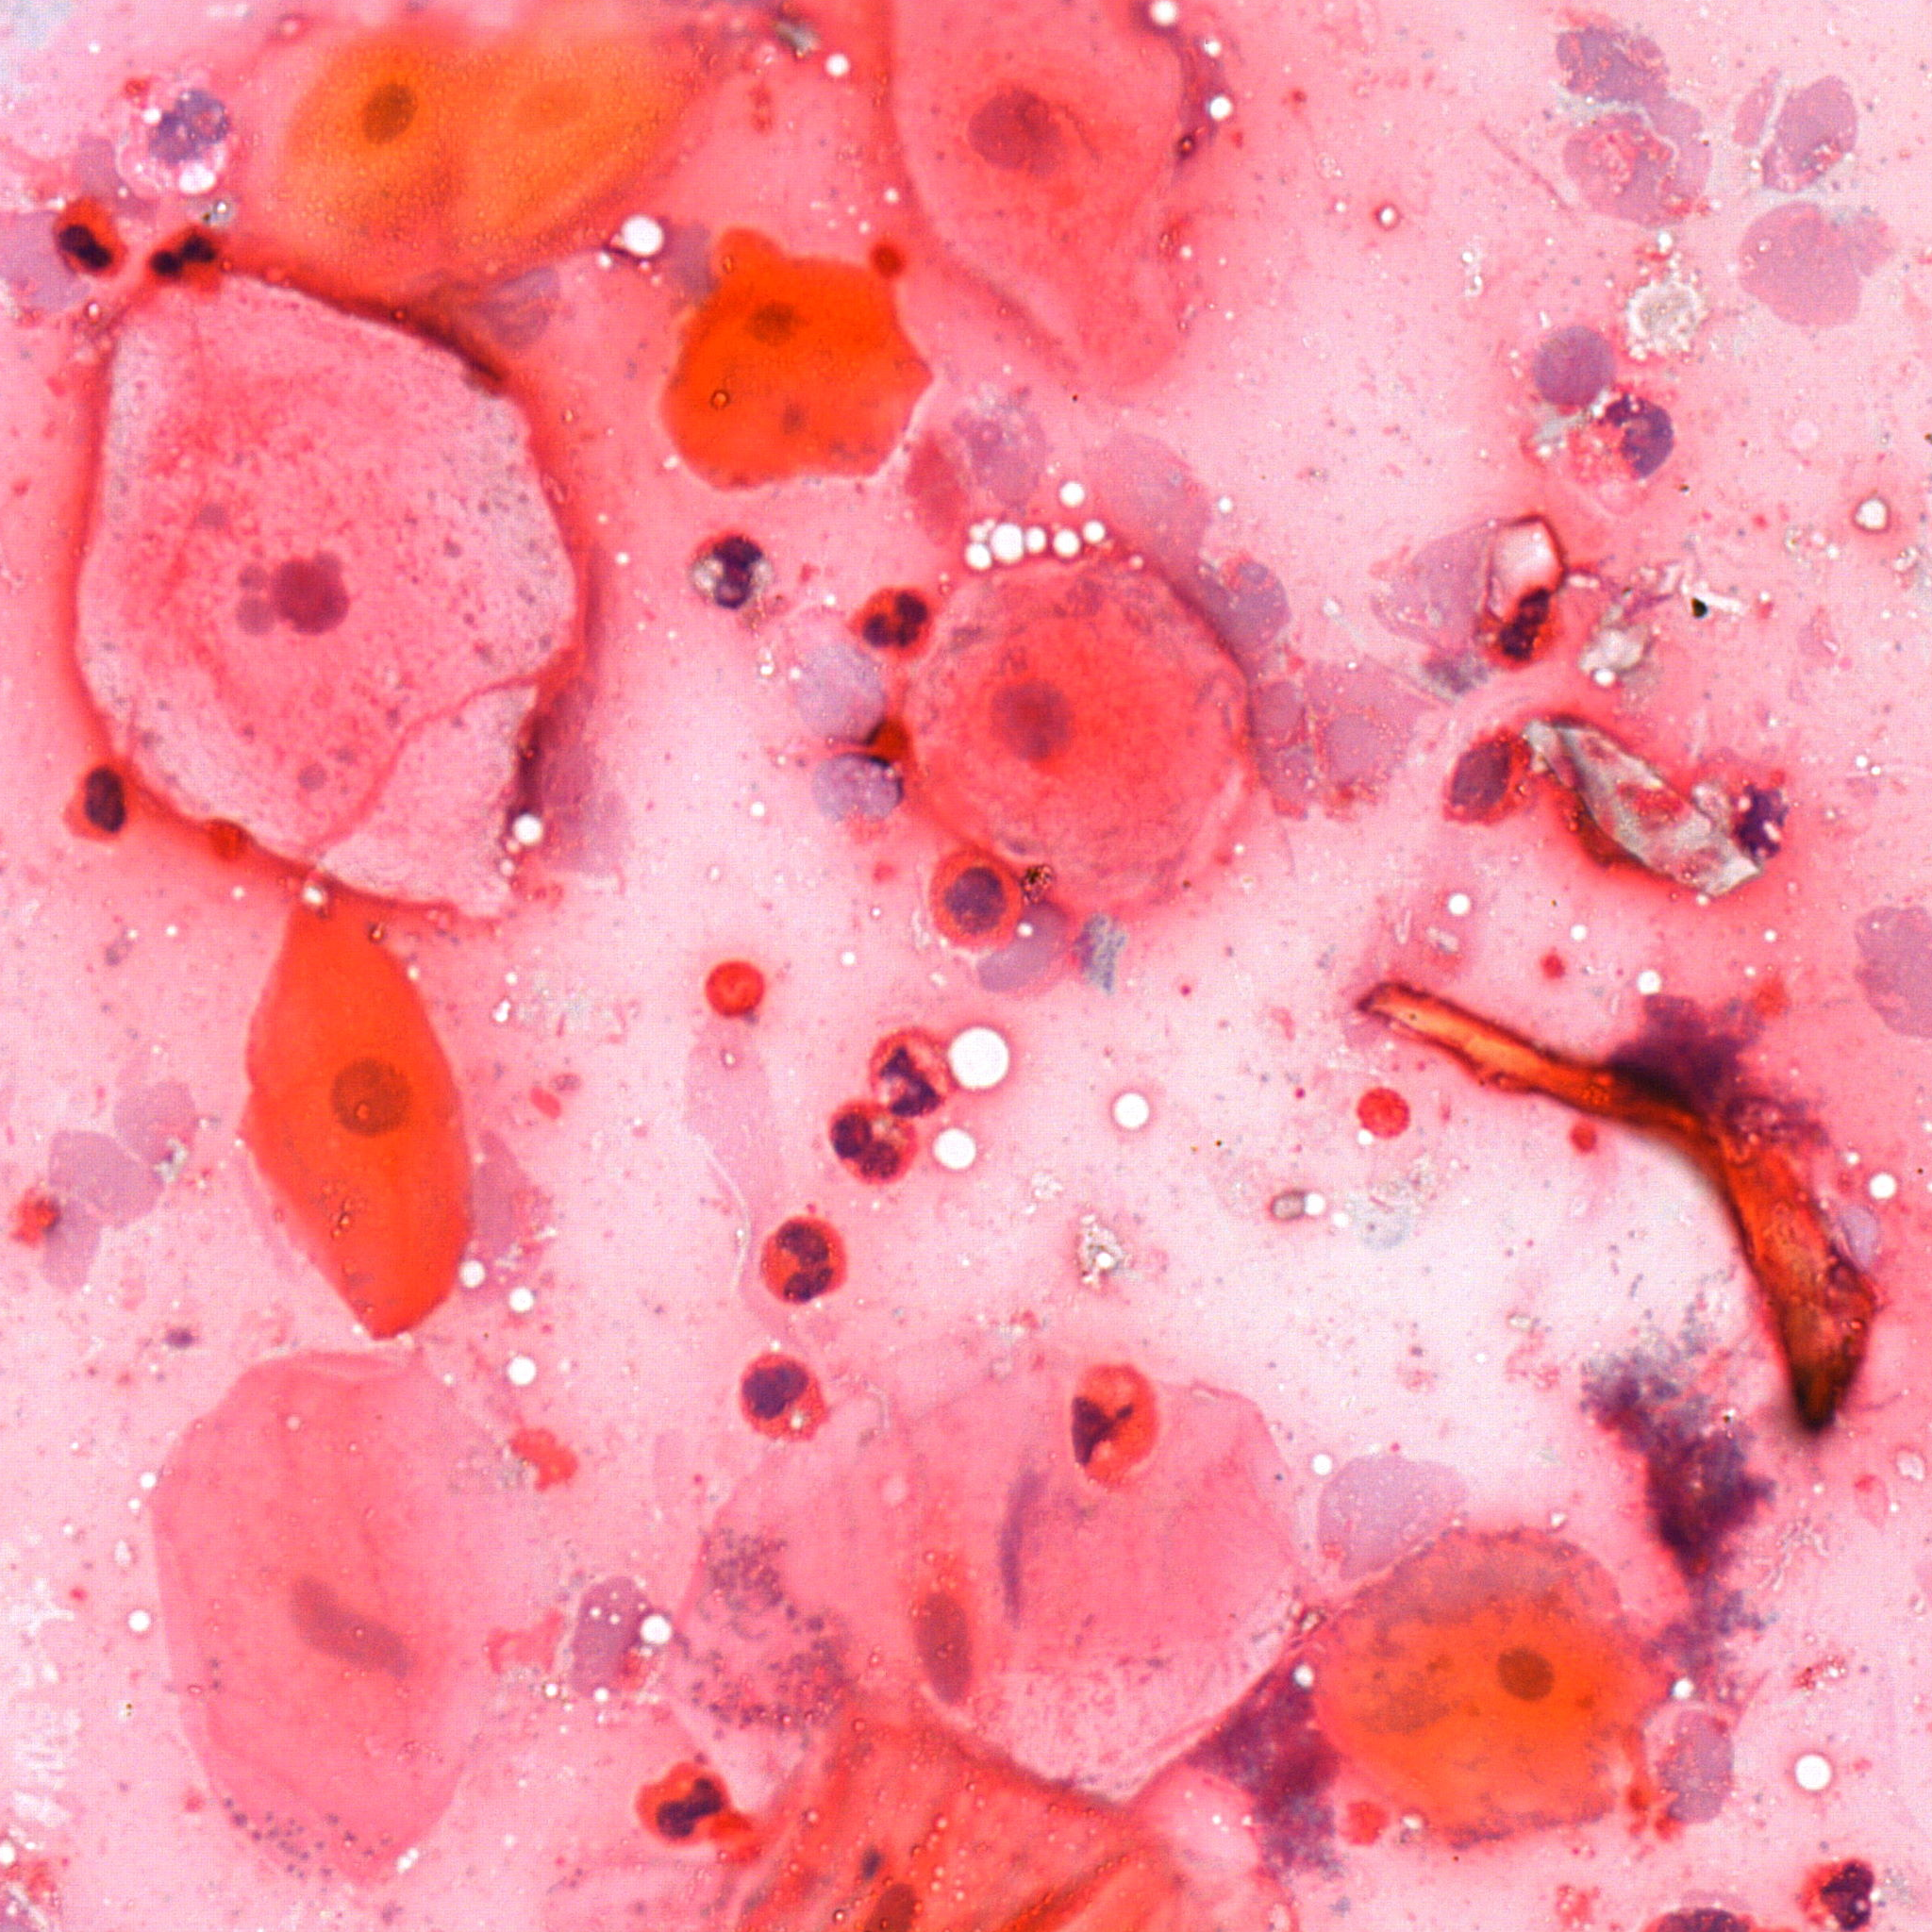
Oral exfoliative cytology (brush sample), Pap stain.
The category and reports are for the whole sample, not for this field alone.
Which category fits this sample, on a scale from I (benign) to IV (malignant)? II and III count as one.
Category I: normal or benign squamous epithelial cells, no cytological atypia.
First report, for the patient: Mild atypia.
Second report, for this slide: Normal.
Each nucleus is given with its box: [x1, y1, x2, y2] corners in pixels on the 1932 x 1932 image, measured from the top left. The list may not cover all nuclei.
Nuclei: [361, 83, 416, 143]; [967, 87, 1067, 175]; [749, 305, 795, 343]; [268, 553, 349, 633]; [991, 680, 1072, 762]; [331, 1058, 411, 1135]; [909, 1589, 973, 1703]; [1496, 1646, 1554, 1701]; [862, 1883, 918, 1931]